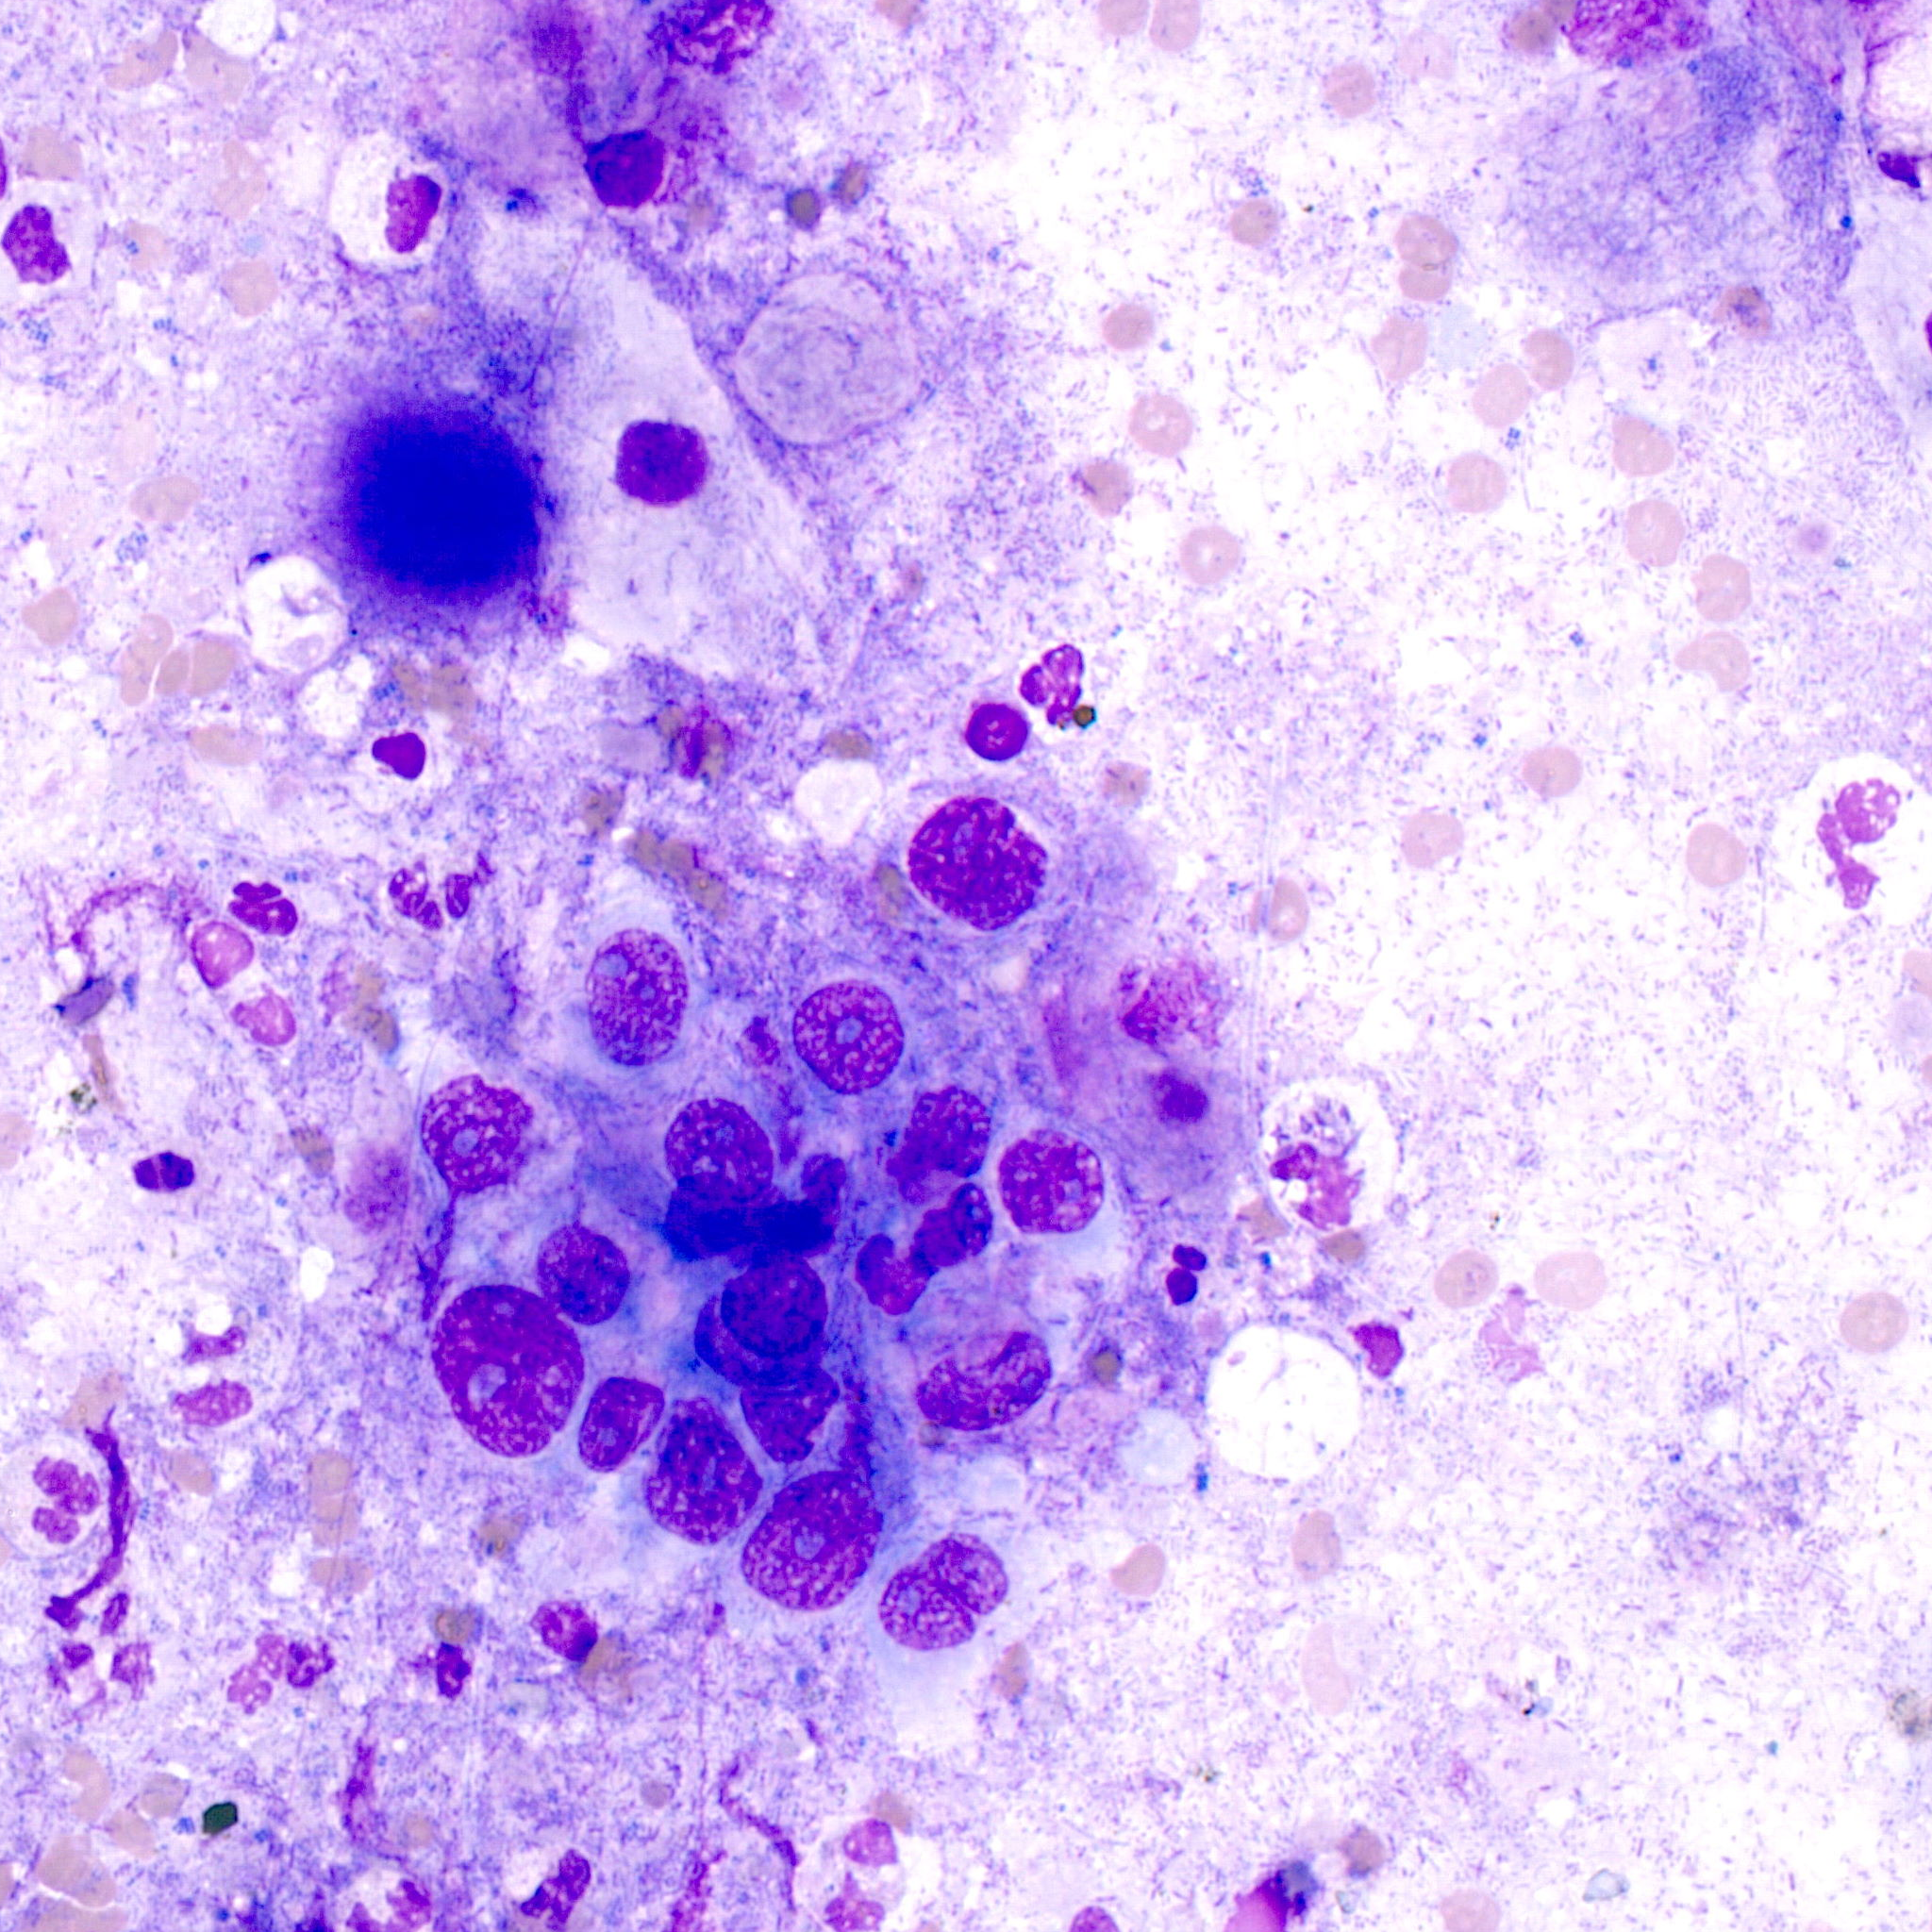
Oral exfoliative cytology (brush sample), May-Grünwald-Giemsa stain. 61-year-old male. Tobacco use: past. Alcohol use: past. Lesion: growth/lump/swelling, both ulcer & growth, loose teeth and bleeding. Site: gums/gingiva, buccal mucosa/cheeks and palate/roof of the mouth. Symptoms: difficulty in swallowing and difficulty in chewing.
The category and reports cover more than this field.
Cytological category of the sample: IV of IV, malignant cells.
Original report on the patient: Squamous cell carcinoma.
Later read of this slide: Malignant cells, SCC.
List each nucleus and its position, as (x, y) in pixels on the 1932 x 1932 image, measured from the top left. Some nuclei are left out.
Nuclei: (622, 167); (1899, 170); (414, 213); (33, 244); (664, 462); (996, 731); (976, 865); (639, 998); (848, 1037); (949, 1132); (475, 1134); (718, 1152); (1050, 1183); (972, 1219); (898, 1274); (583, 1275); (774, 1308); (506, 1372); (984, 1381); (788, 1417); (702, 1470); (809, 1542); (942, 1594)